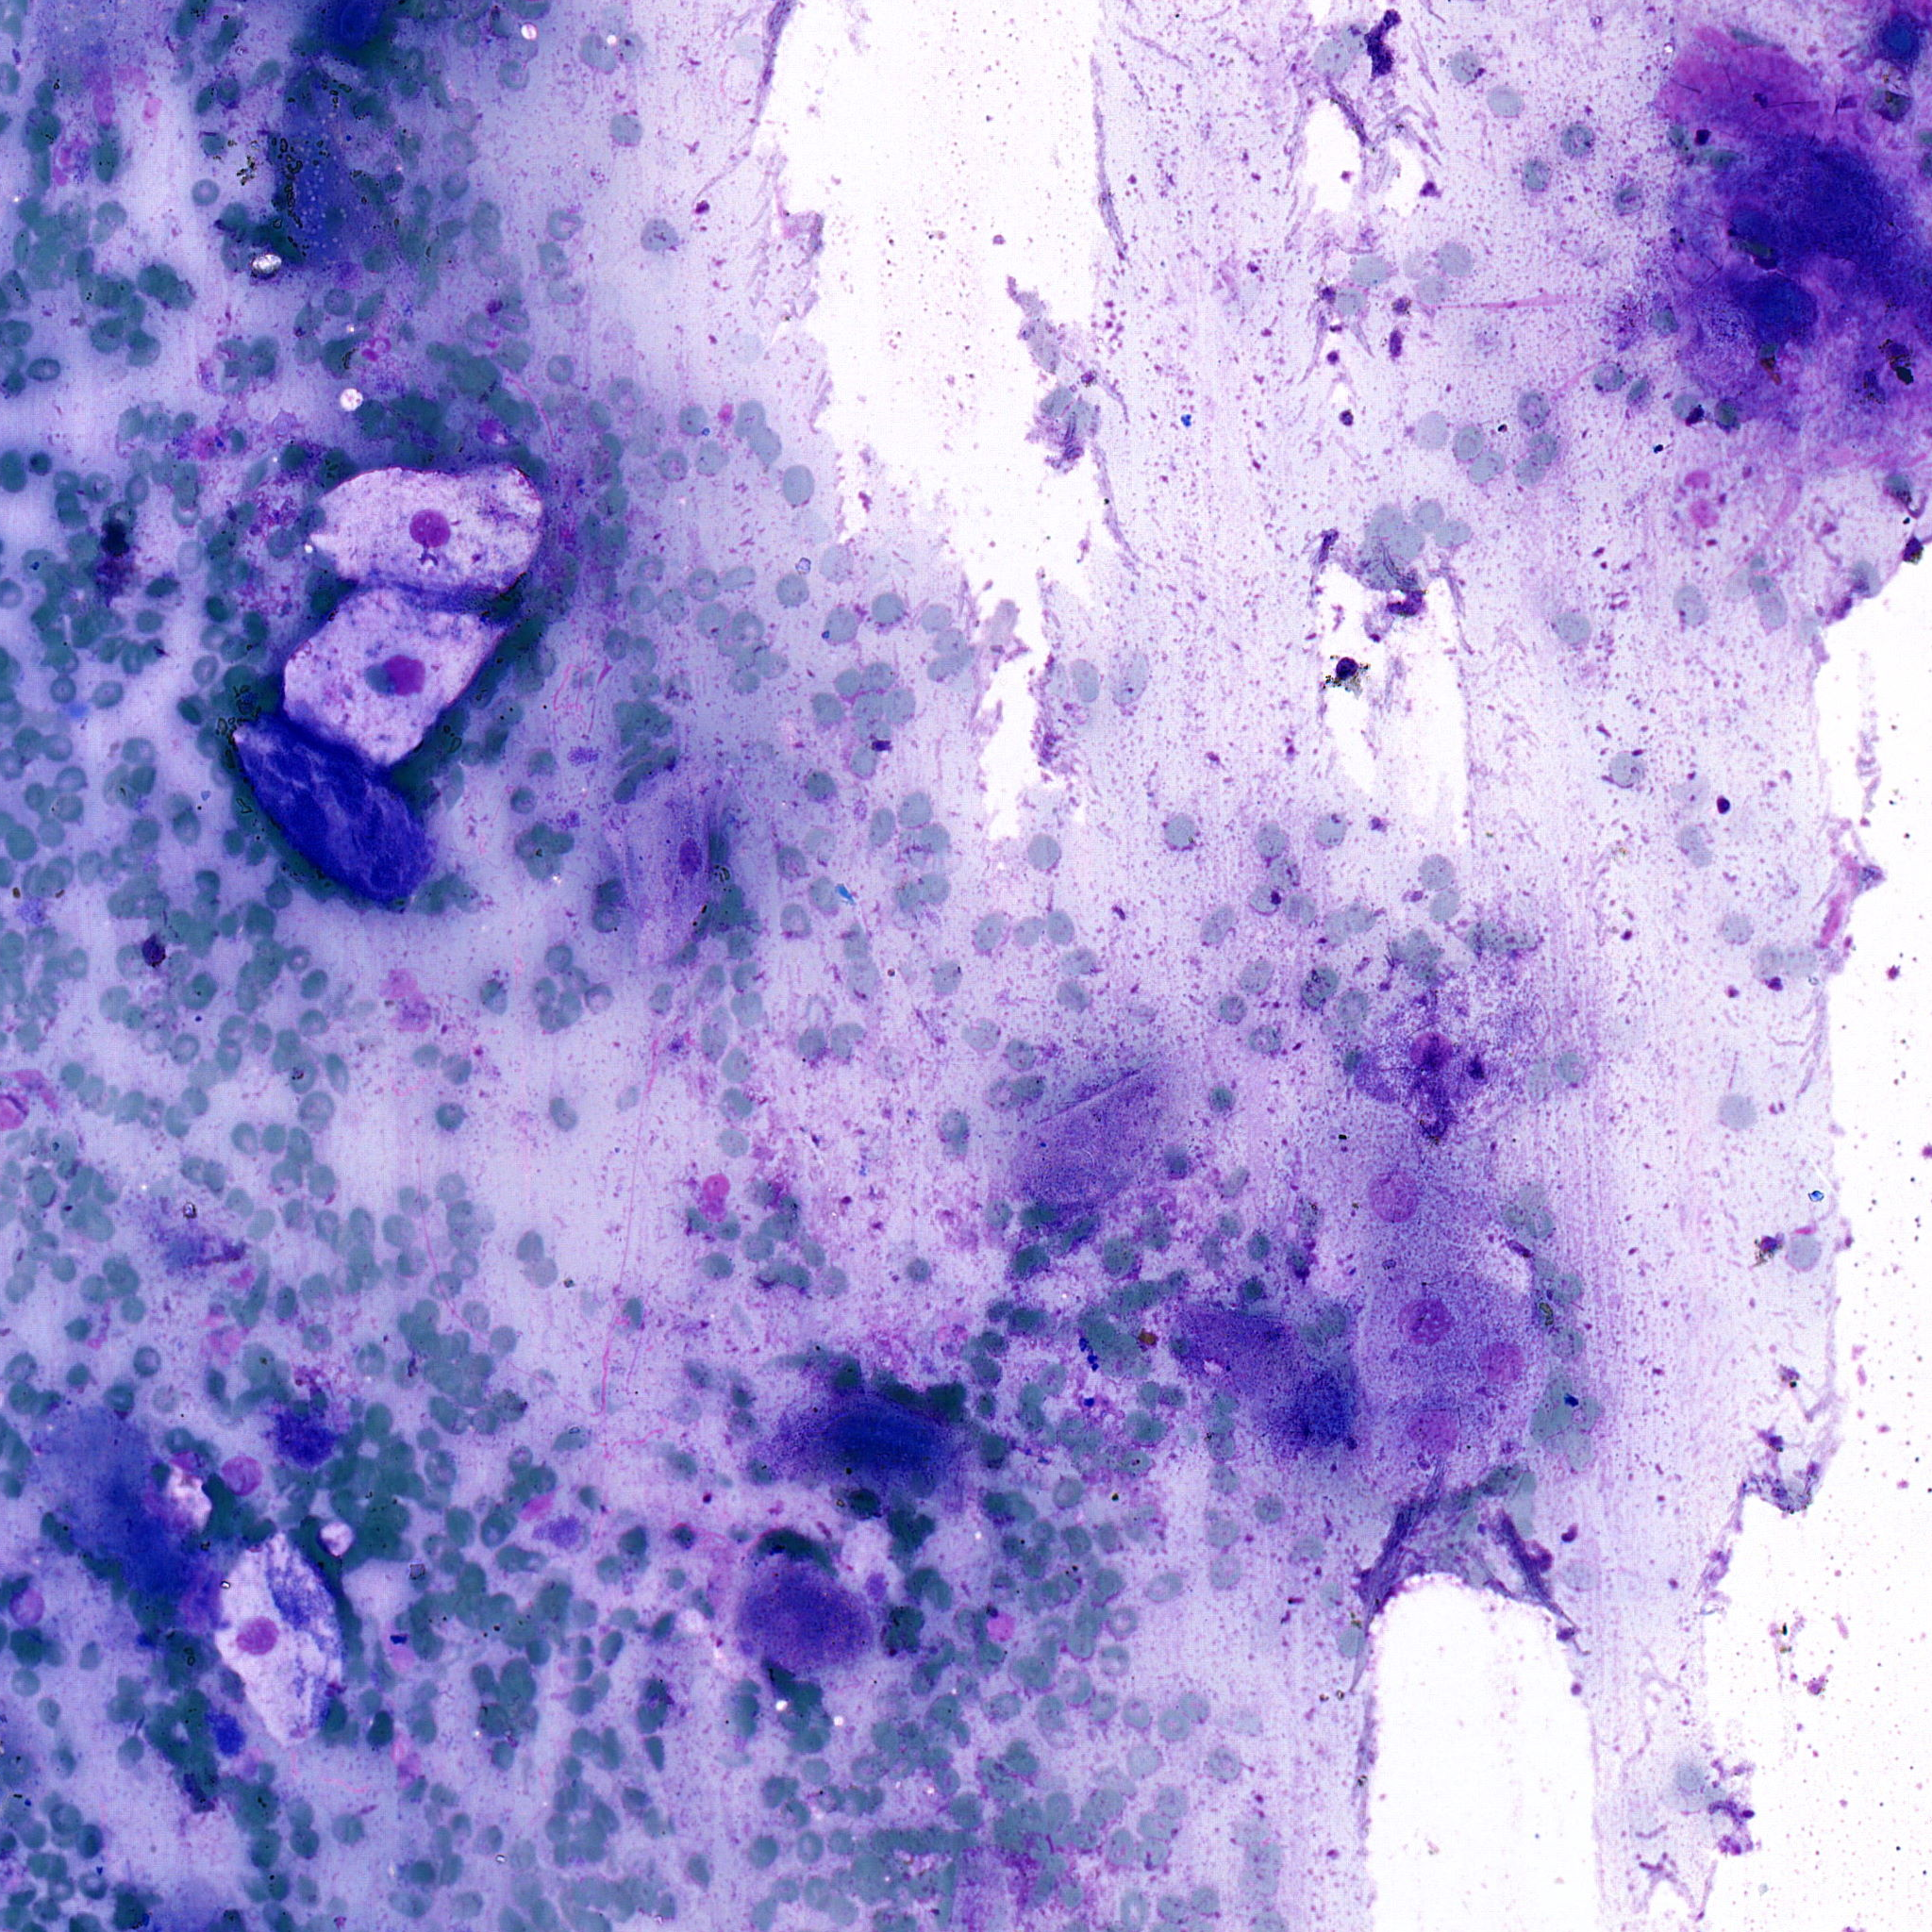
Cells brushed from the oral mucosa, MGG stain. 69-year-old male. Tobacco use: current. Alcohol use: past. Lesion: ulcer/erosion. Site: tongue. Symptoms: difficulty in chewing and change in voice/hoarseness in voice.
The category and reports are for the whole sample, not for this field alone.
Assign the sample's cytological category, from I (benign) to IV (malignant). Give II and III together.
Category I: normal or benign squamous epithelial cells, no cytological atypia.
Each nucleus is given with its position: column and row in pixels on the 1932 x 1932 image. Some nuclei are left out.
Nuclei: column 429, row 528; column 403, row 675; column 256, row 1635
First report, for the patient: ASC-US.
Second report, for this slide: NILM.